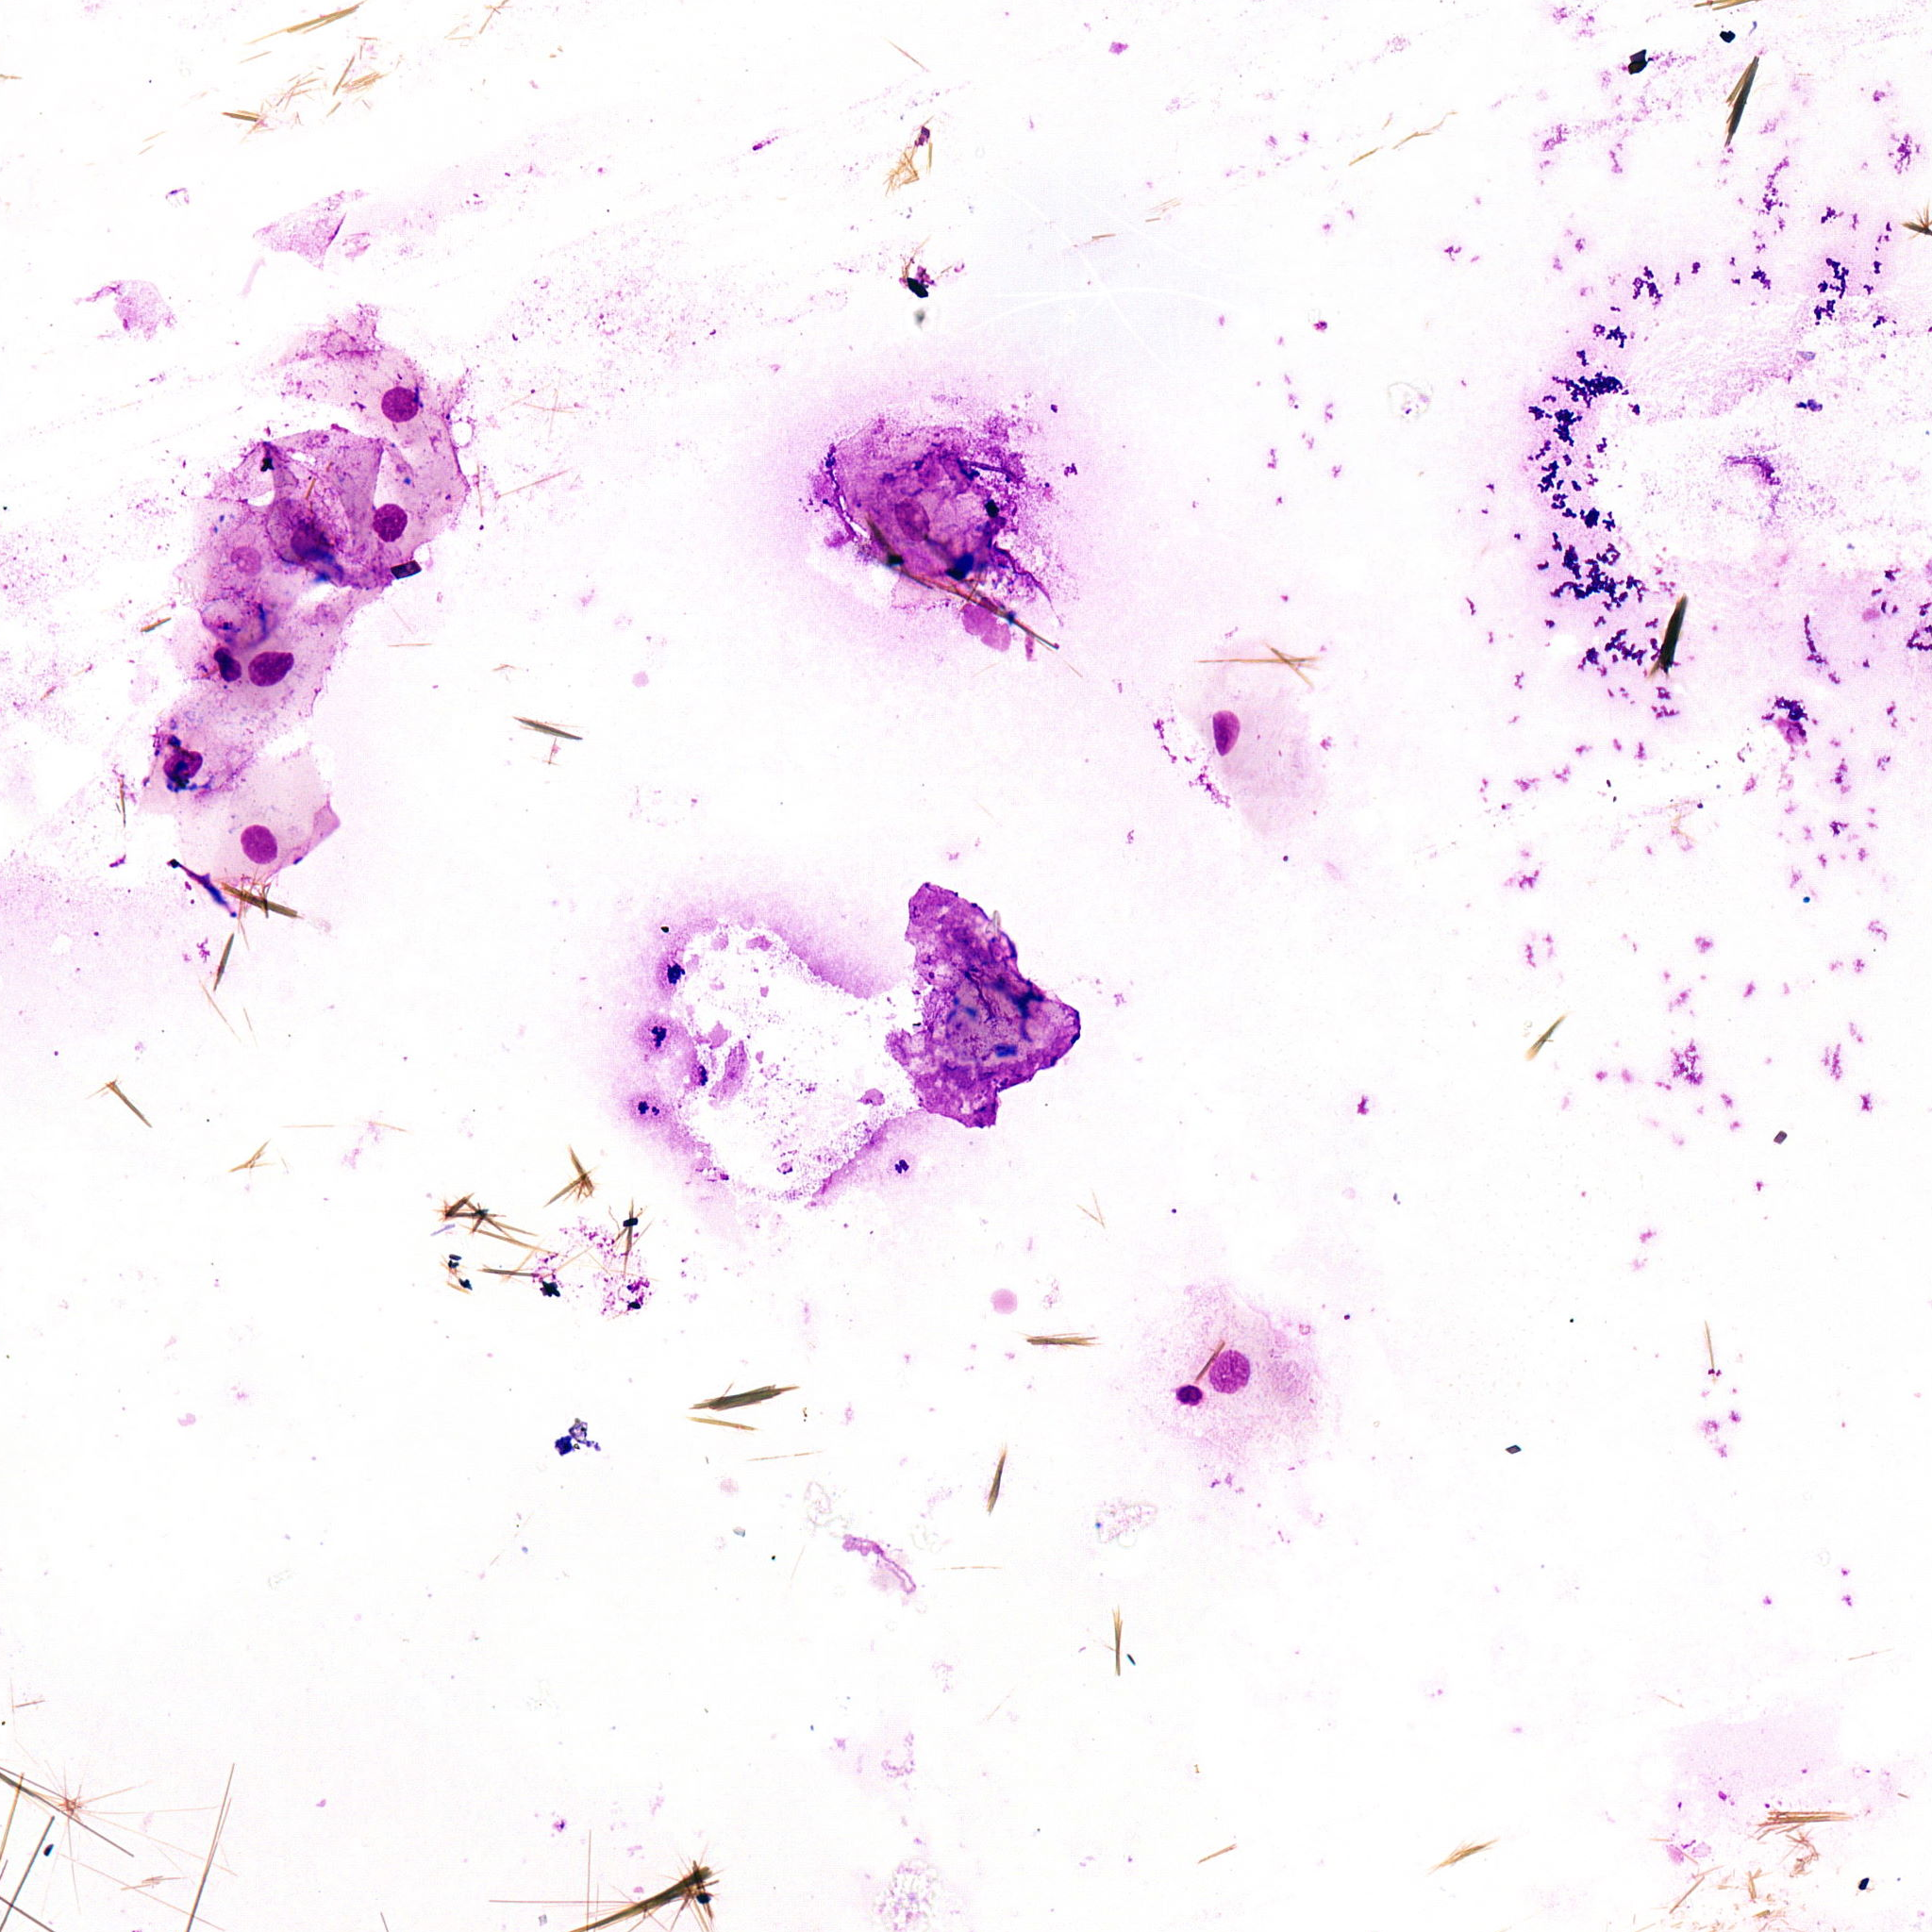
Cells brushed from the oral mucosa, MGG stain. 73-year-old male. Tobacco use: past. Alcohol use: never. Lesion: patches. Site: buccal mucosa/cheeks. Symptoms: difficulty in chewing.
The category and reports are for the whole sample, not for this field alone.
Sample category I (scale I to IV): benign squamous cells without atypia.
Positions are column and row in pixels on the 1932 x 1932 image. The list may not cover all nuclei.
Nuclei: column 399, row 403; column 912, row 520; column 390, row 523; column 308, row 542; column 271, row 669; column 1226, row 733; column 183, row 766; column 260, row 843; column 1228, row 1371
Original report on the patient: Normal.
Later read of this slide: NILM.